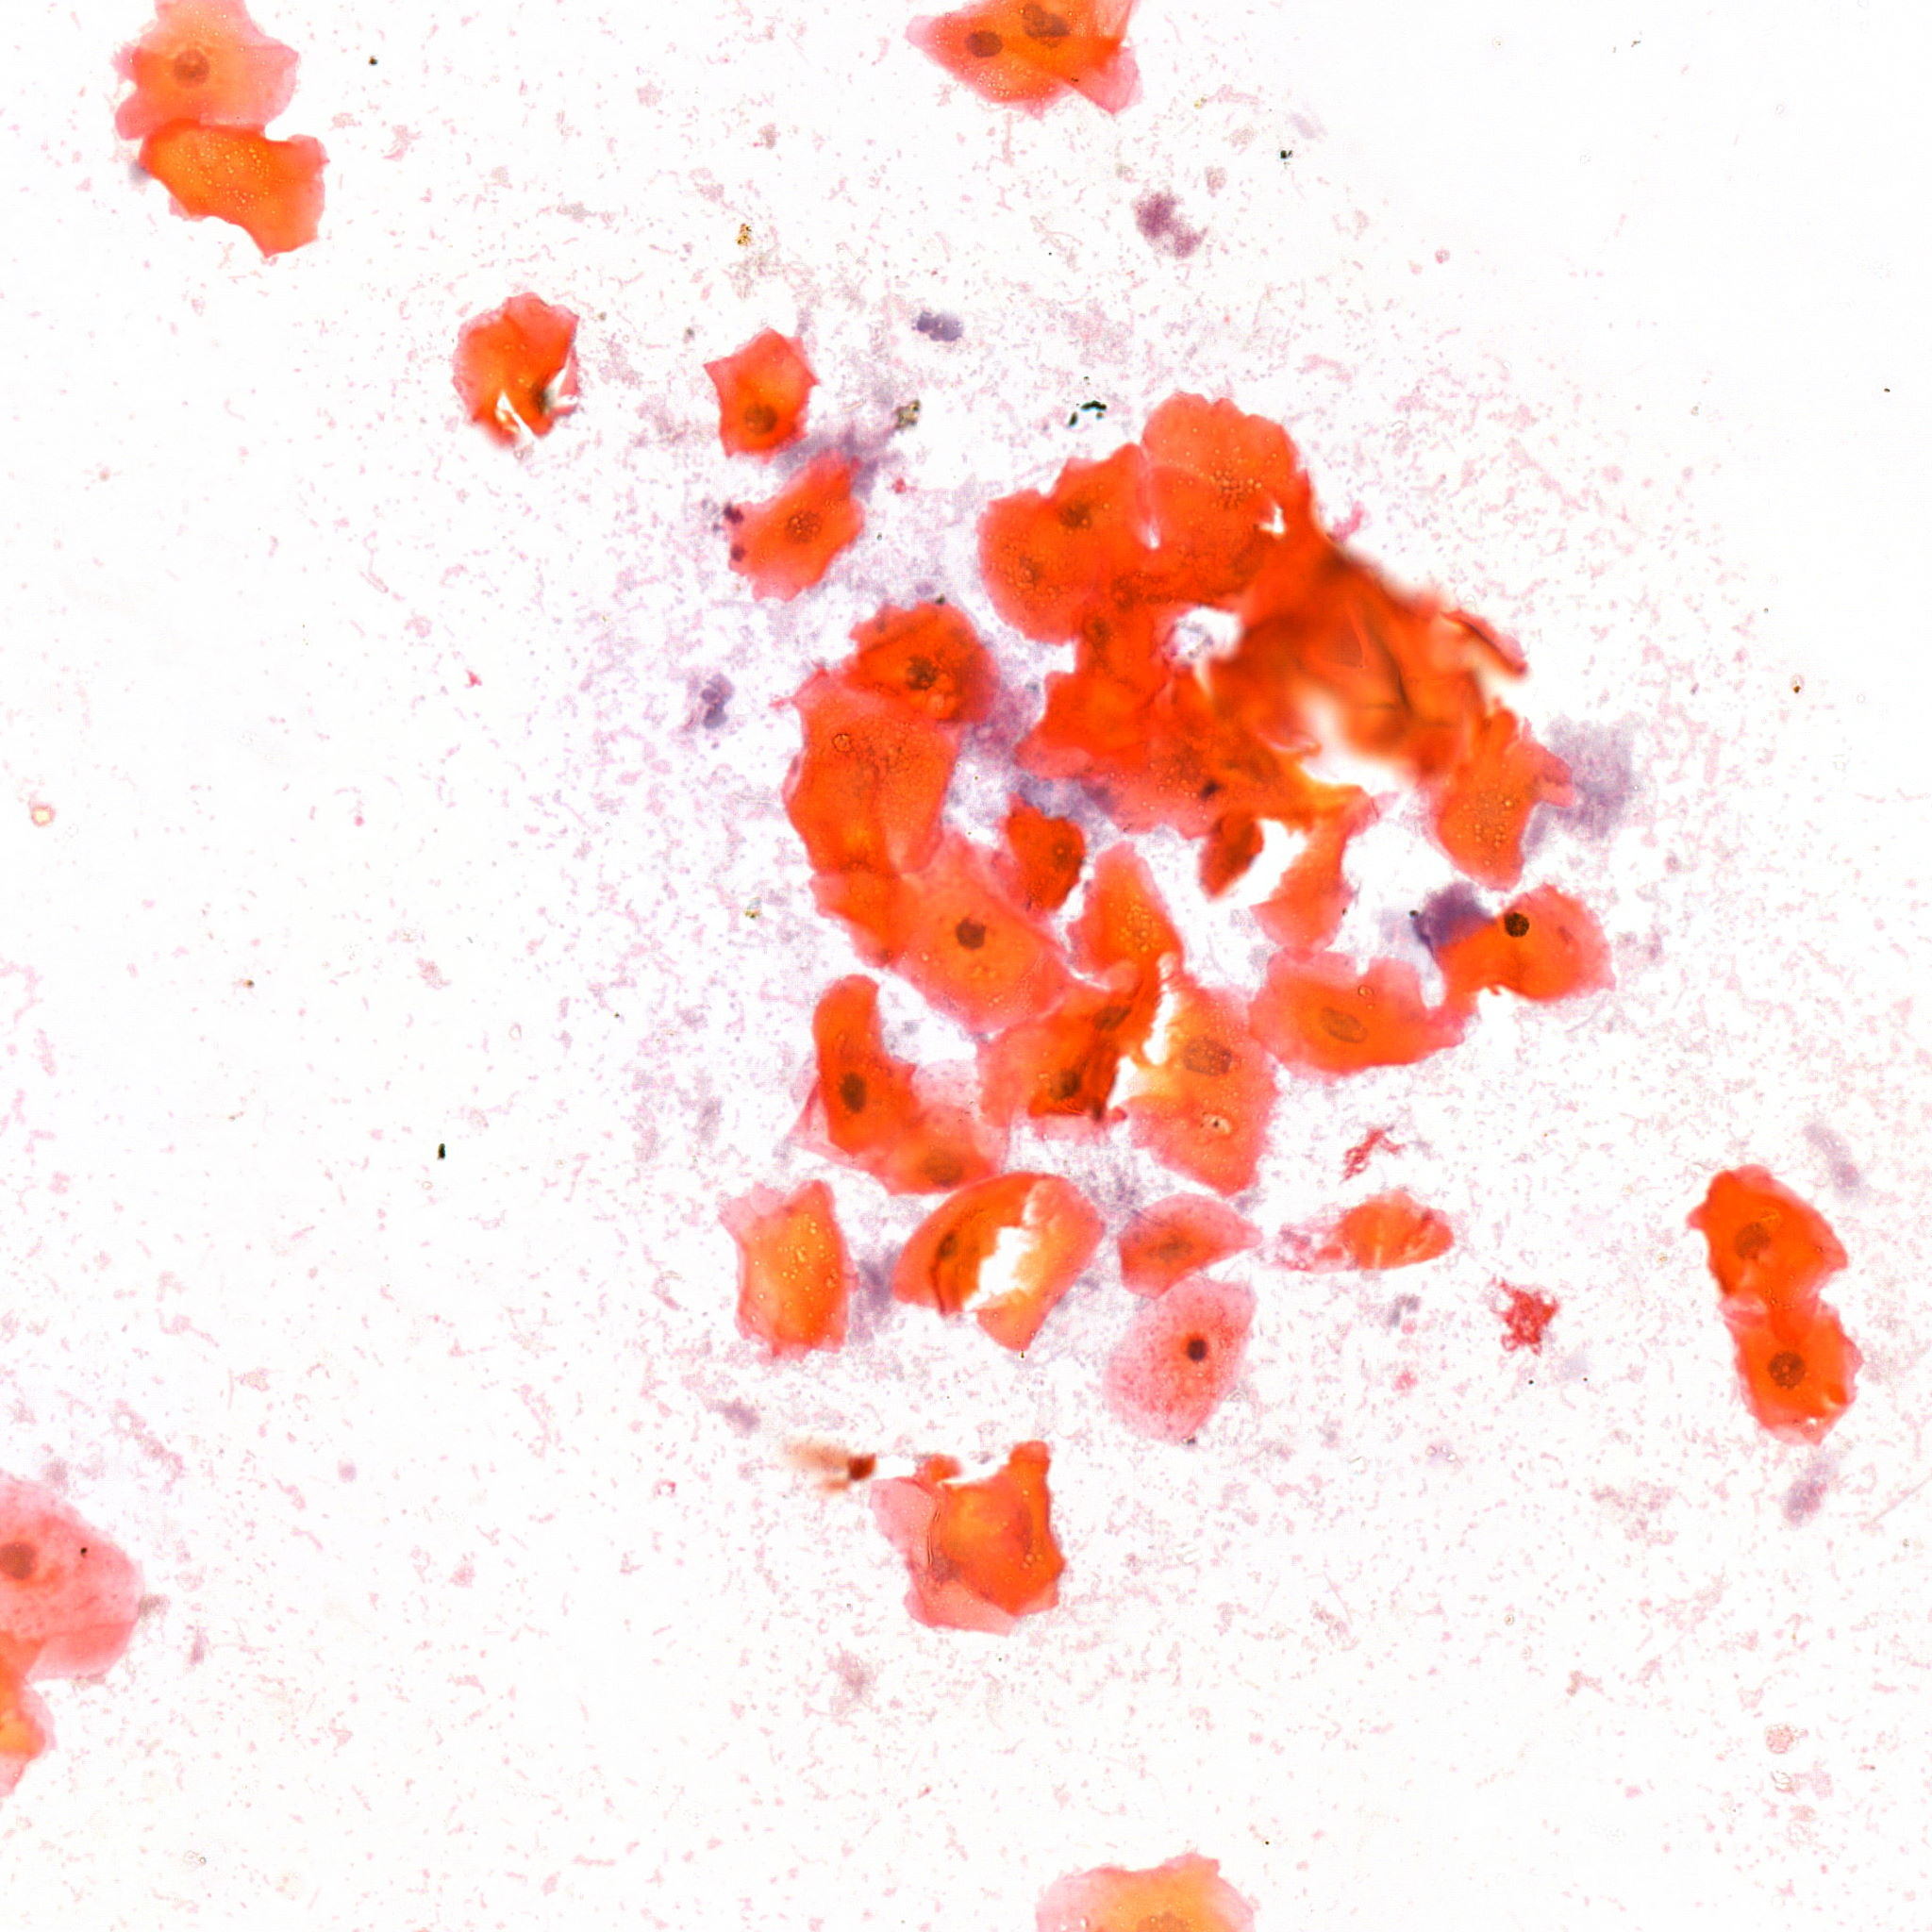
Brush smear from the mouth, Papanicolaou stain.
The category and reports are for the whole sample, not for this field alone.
The sample was graded category I on a scale from I to IV: normal or benign squamous epithelial cells, no cytological atypia.
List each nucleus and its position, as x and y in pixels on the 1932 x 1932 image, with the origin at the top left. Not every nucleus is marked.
Nuclei: x=1046, y=20; x=983, y=43; x=192, y=68; x=760, y=418; x=1072, y=515; x=804, y=526; x=921, y=674; x=971, y=935; x=1112, y=1016; x=1344, y=1025; x=1207, y=1056; x=855, y=1092; x=944, y=1169; x=1754, y=1240; x=948, y=1247; x=1176, y=1251; x=1196, y=1347; x=1787, y=1369; x=19, y=1561; x=945, y=1568; x=1168, y=1921
First report, for the patient: Focal dense lymphocytic infiltrate with fibrosis.
Second report, for this slide: Normal, uneven smear.